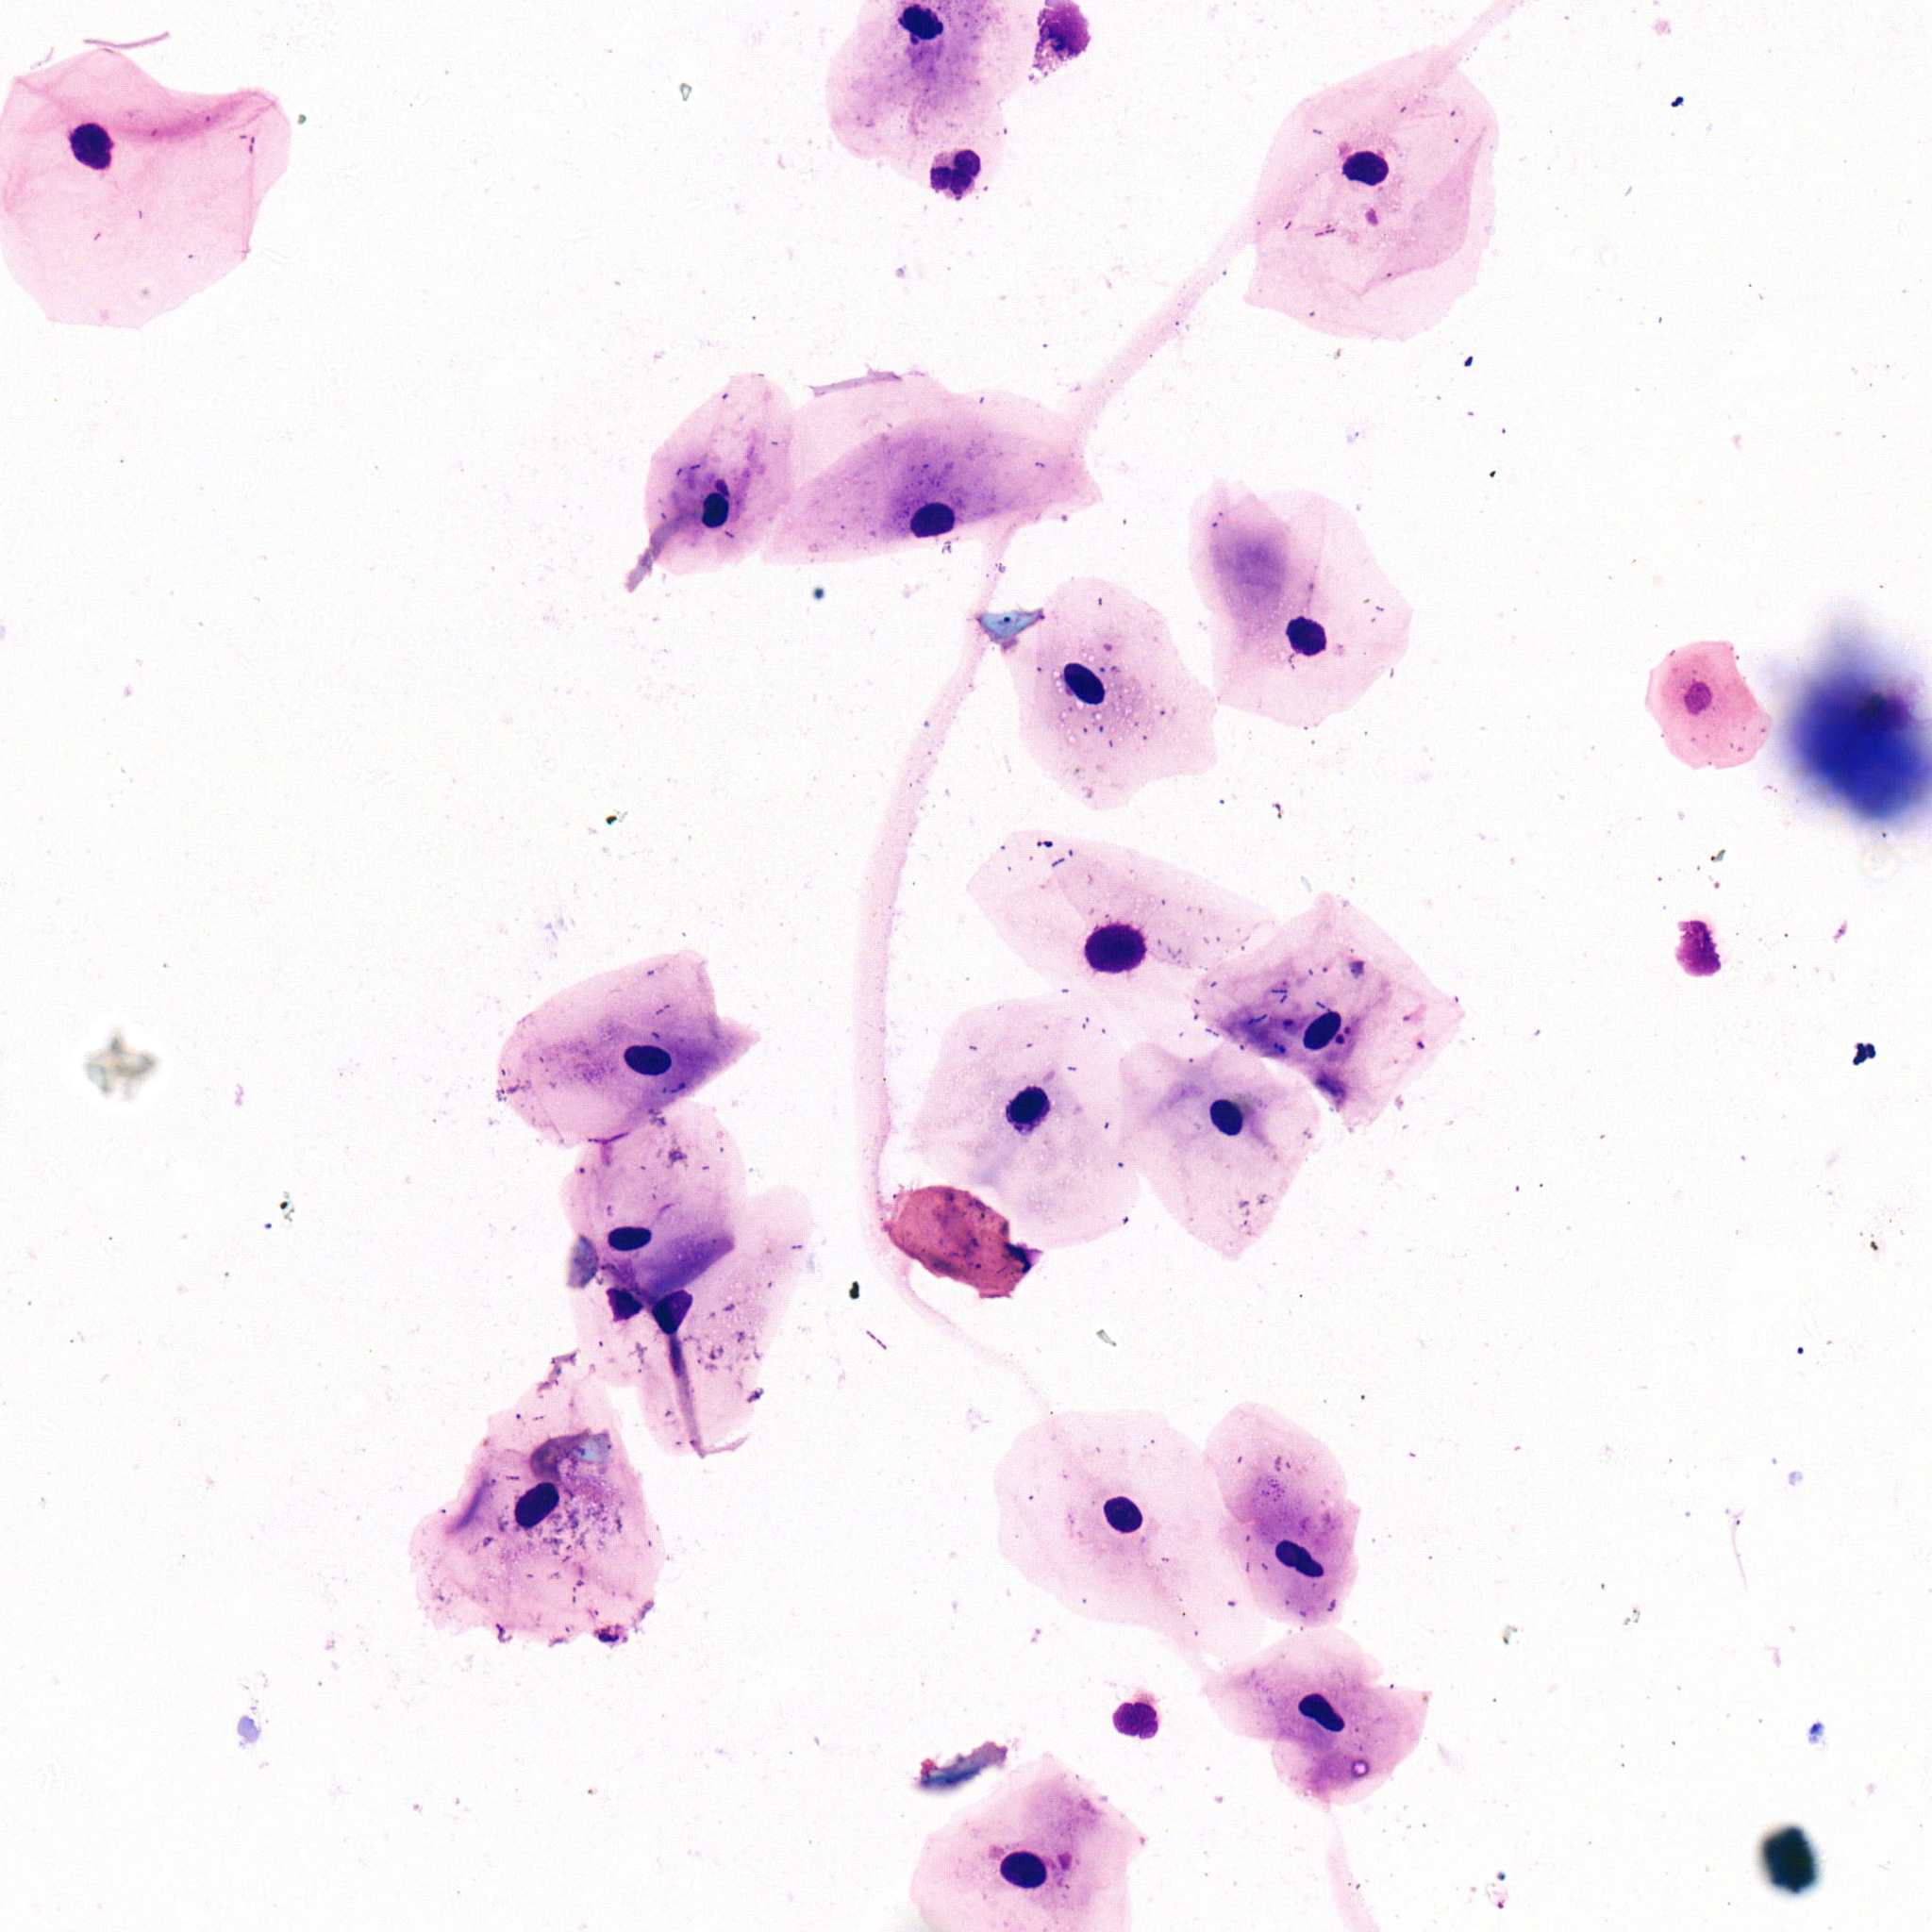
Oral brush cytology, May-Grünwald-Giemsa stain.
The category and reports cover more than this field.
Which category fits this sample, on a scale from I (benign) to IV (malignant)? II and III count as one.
Category I: benign squamous cells without atypia.
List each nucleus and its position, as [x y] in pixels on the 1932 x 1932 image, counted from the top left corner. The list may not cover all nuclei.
Nuclei: [922 24]; [92 147]; [1366 168]; [716 510]; [933 520]; [1307 636]; [1084 683]; [1699 699]; [1115 949]; [1322 1031]; [648 1060]; [1028 1110]; [1226 1118]; [629 1239]; [673 1312]; [538 1506]; [1123 1515]; [1299 1558]; [1321 1713]; [1024 1870]
Patient's initial cytology report: Normal.
Review of this slide: Normal.